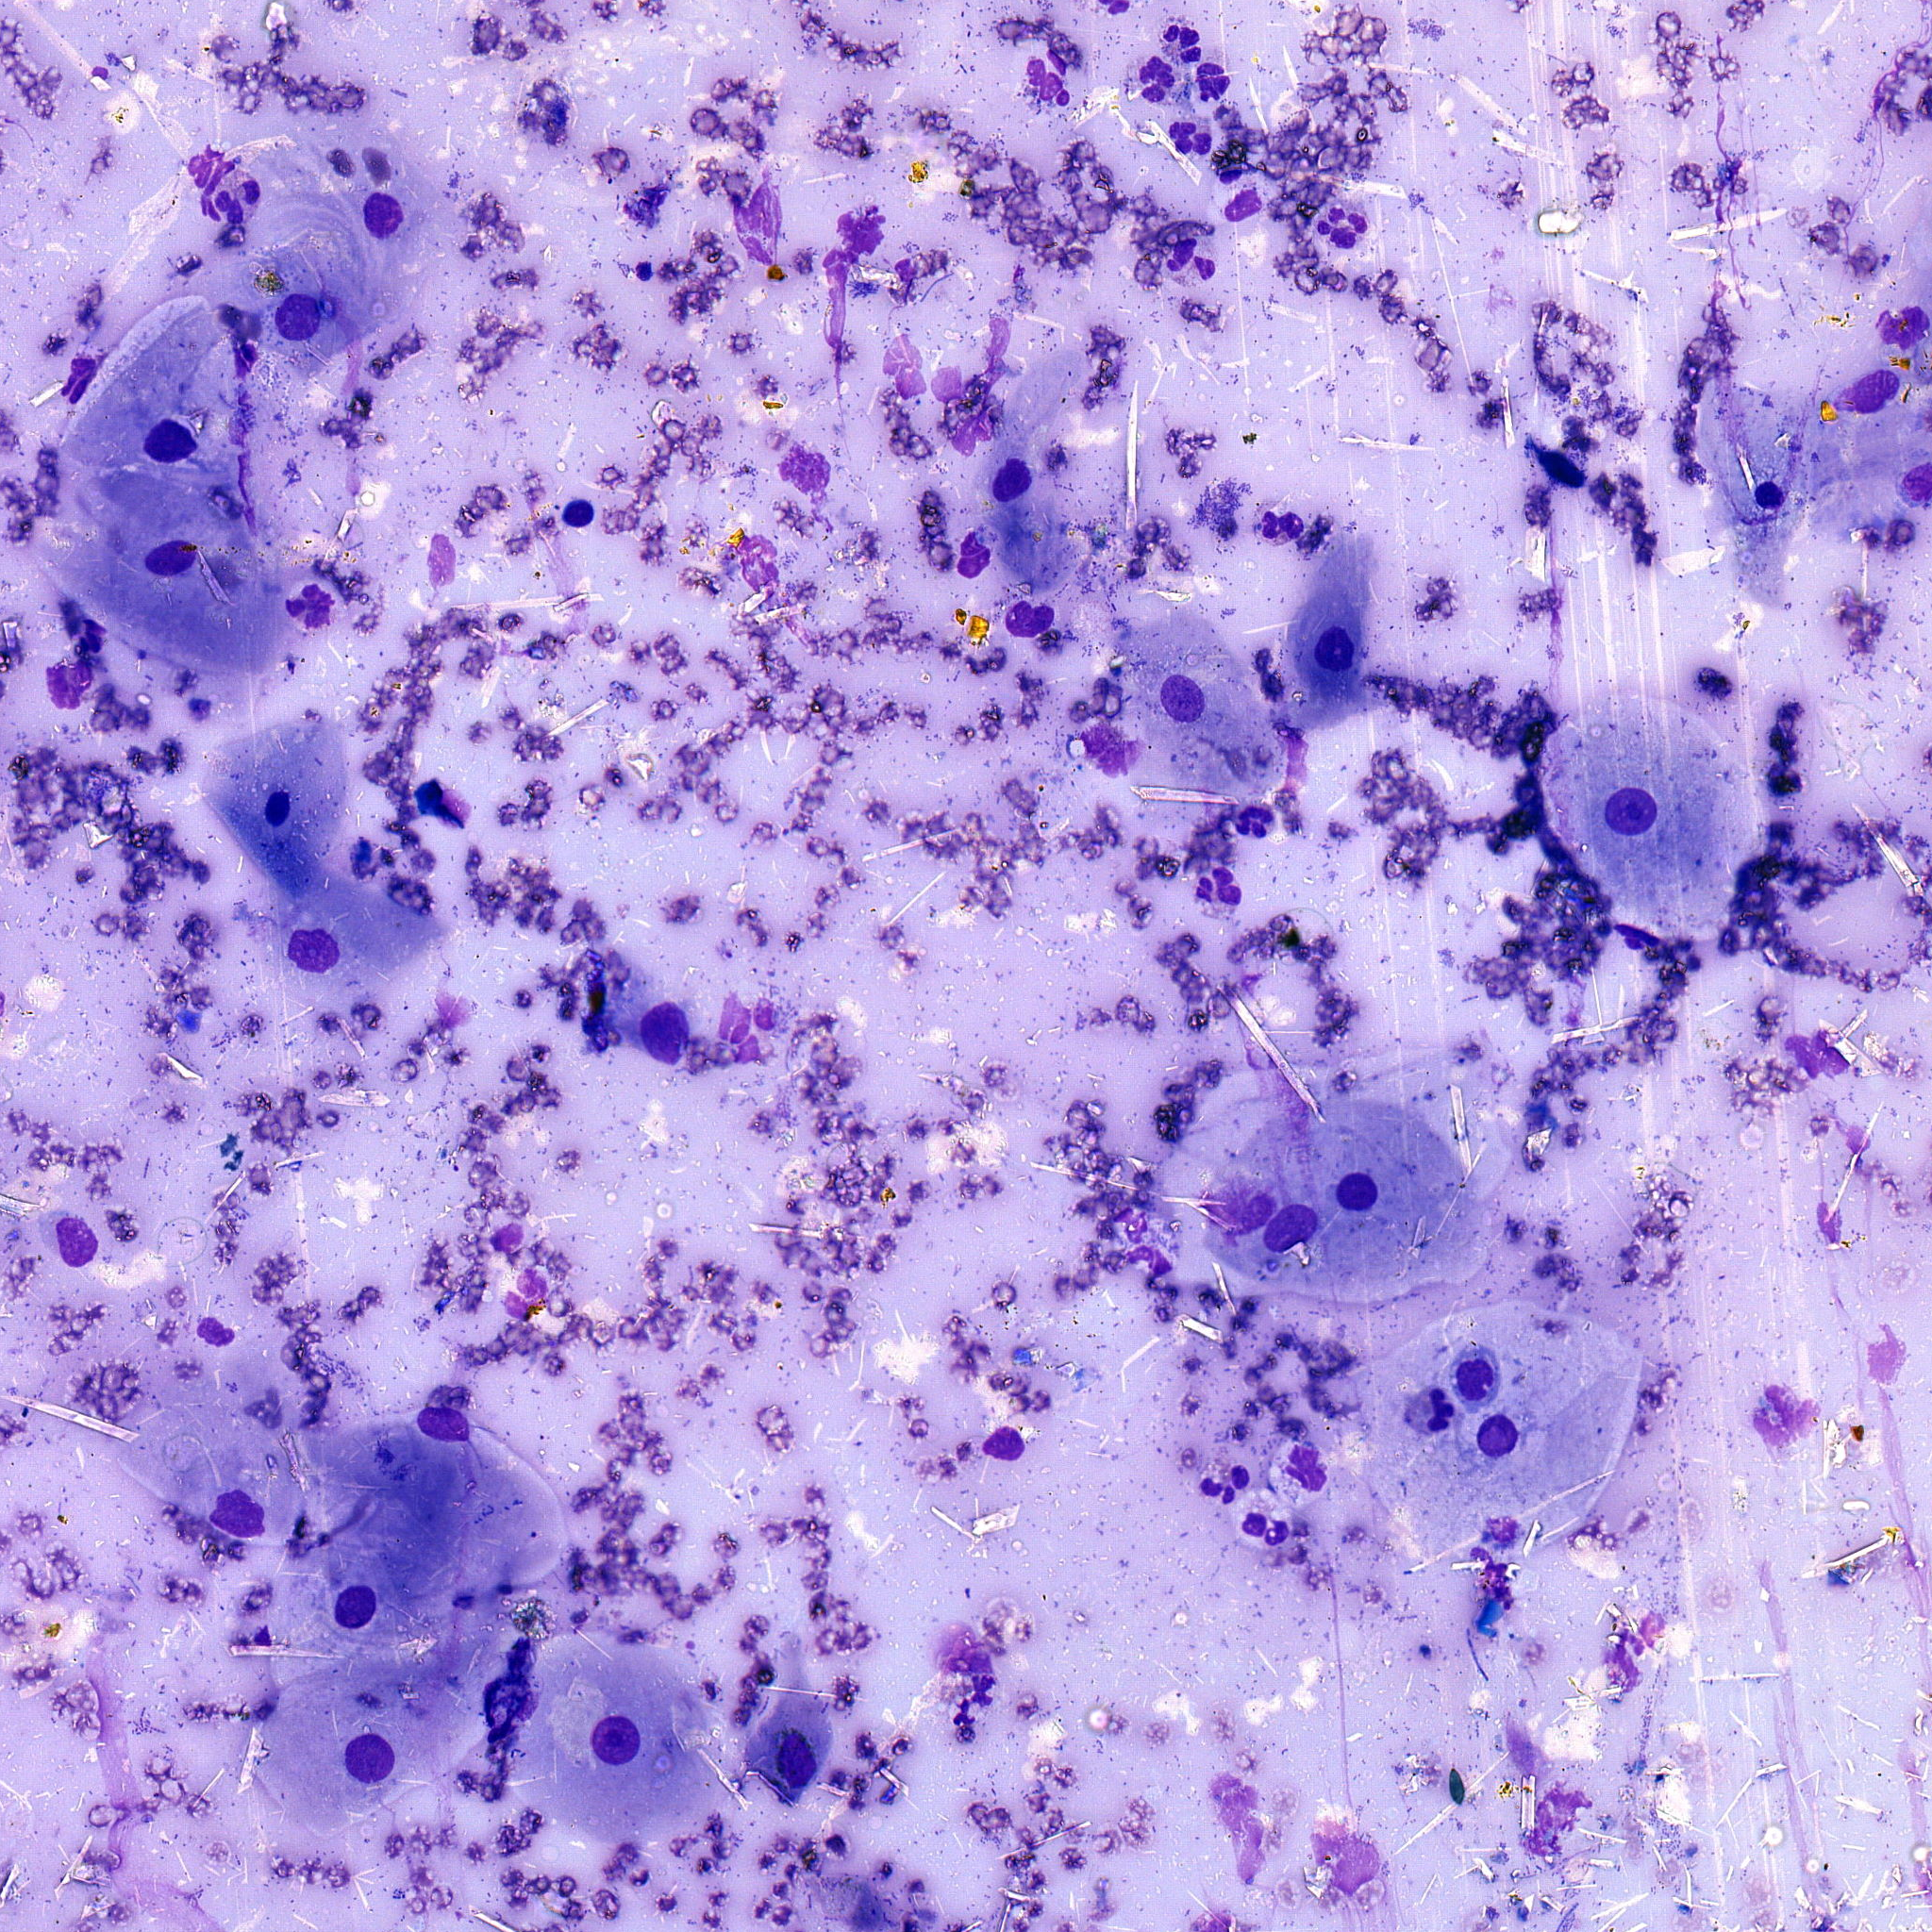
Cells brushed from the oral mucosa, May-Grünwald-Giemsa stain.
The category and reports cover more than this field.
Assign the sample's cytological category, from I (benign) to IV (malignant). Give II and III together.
Category IV: malignant cells with marked atypia.
Patient's initial cytology report: Squamous cell carcinoma.
Review of this slide: SCC.
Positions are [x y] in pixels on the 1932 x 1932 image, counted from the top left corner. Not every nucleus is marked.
Nuclei: [298 317]; [170 440]; [1011 479]; [1770 495]; [170 558]; [1335 648]; [1183 698]; [276 807]; [1631 811]; [1357 1191]; [1475 1380]; [1497 1435]; [355 1607]; [616 1740]; [369 1758]; [796 1761]